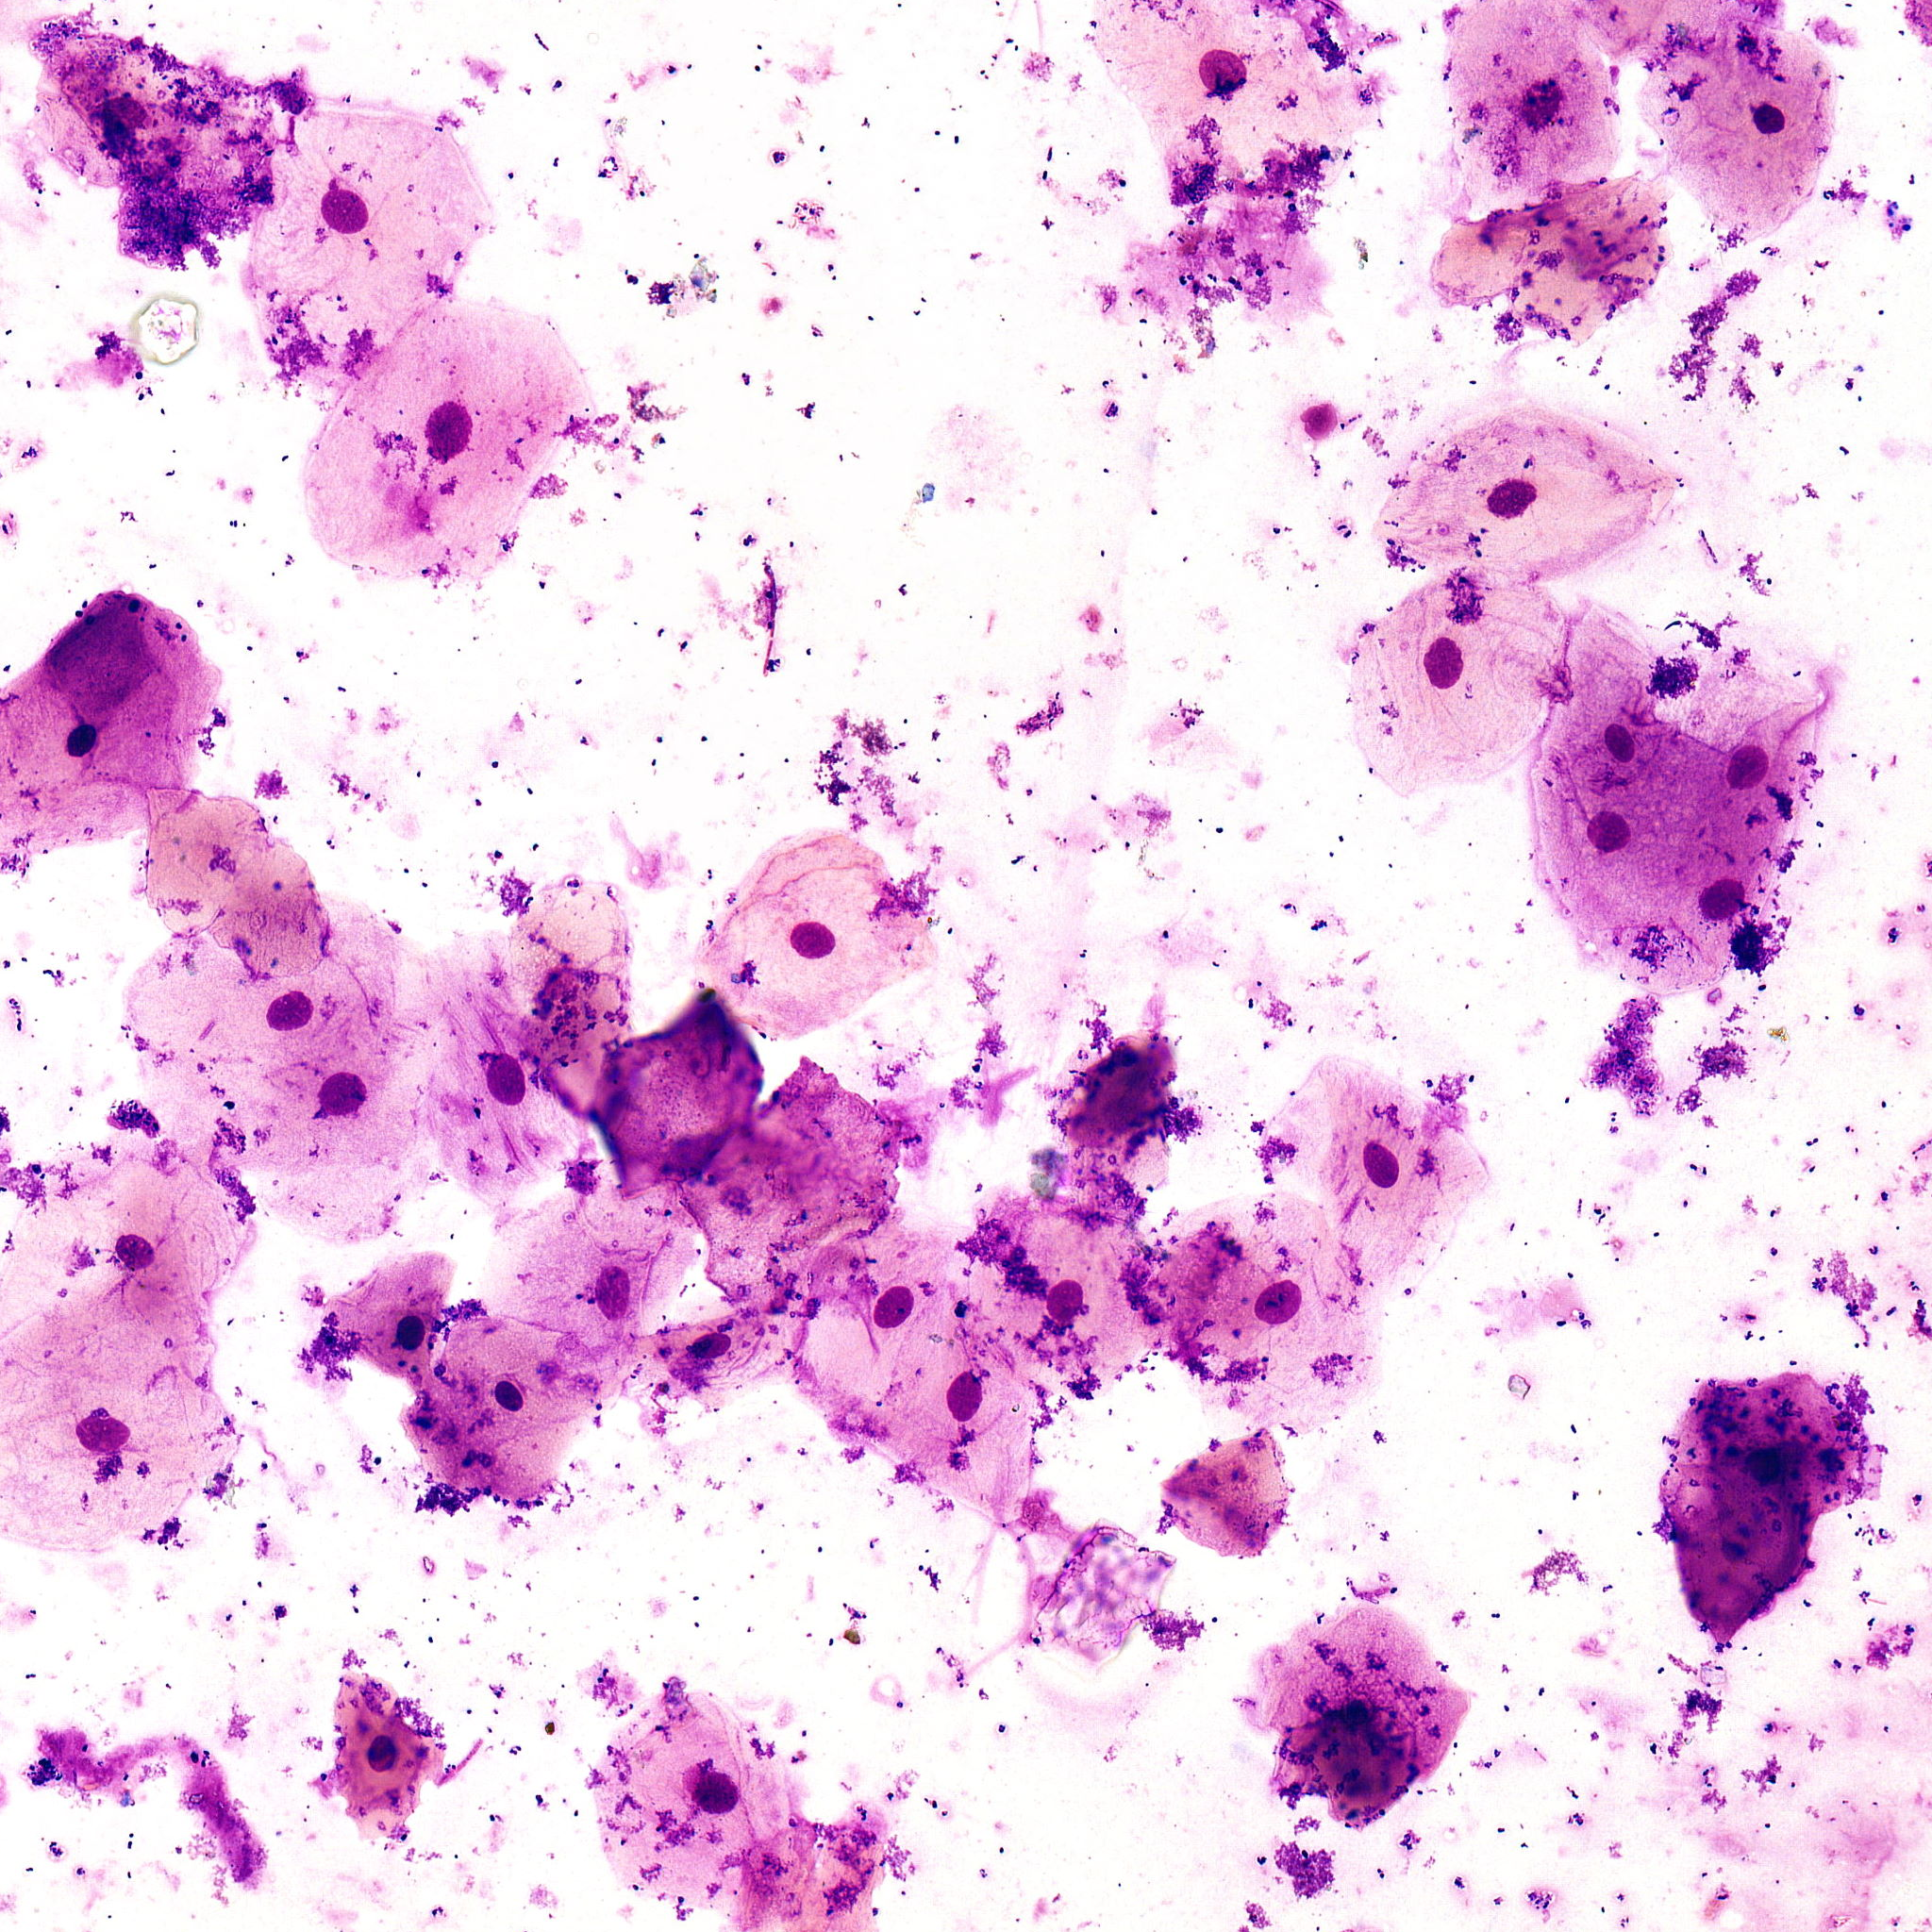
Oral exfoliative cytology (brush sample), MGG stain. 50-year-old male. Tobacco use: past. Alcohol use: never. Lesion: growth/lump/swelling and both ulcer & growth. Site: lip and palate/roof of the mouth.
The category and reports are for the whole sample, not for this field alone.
The sample was graded category I on a scale from I to IV: normal or benign squamous epithelial cells, no cytological atypia.
Patient's initial cytology report: Normal.
Review of this slide: Normal, smear quality, not good.
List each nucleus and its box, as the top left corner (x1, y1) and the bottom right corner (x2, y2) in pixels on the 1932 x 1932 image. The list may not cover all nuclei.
Nuclei: x1=1198, y1=49, x2=1246, y2=100; x1=1521, y1=80, x2=1563, y2=126; x1=1750, y1=102, x2=1784, y2=133; x1=321, y1=178, x2=367, y2=233; x1=425, y1=400, x2=472, y2=463; x1=1487, y1=477, x2=1537, y2=519; x1=1424, y1=637, x2=1463, y2=688; x1=66, y1=724, x2=96, y2=756; x1=1604, y1=724, x2=1634, y2=762; x1=1726, y1=744, x2=1769, y2=791; x1=1587, y1=810, x2=1630, y2=852; x1=1699, y1=879, x2=1746, y2=922; x1=791, y1=923, x2=835, y2=958; x1=265, y1=991, x2=312, y2=1030; x1=486, y1=1053, x2=525, y2=1104; x1=313, y1=1072, x2=367, y2=1118; x1=1362, y1=1143, x2=1398, y2=1188; x1=115, y1=1234, x2=154, y2=1271; x1=594, y1=1266, x2=629, y2=1319; x1=1254, y1=1279, x2=1301, y2=1324; x1=1047, y1=1279, x2=1089, y2=1324; x1=873, y1=1286, x2=913, y2=1327; x1=391, y1=1315, x2=425, y2=1350; x1=685, y1=1332, x2=730, y2=1358; x1=494, y1=1381, x2=523, y2=1410; x1=946, y1=1371, x2=981, y2=1421; x1=75, y1=1415, x2=129, y2=1452; x1=1748, y1=1446, x2=1785, y2=1484; x1=368, y1=1735, x2=396, y2=1773; x1=684, y1=1761, x2=739, y2=1814